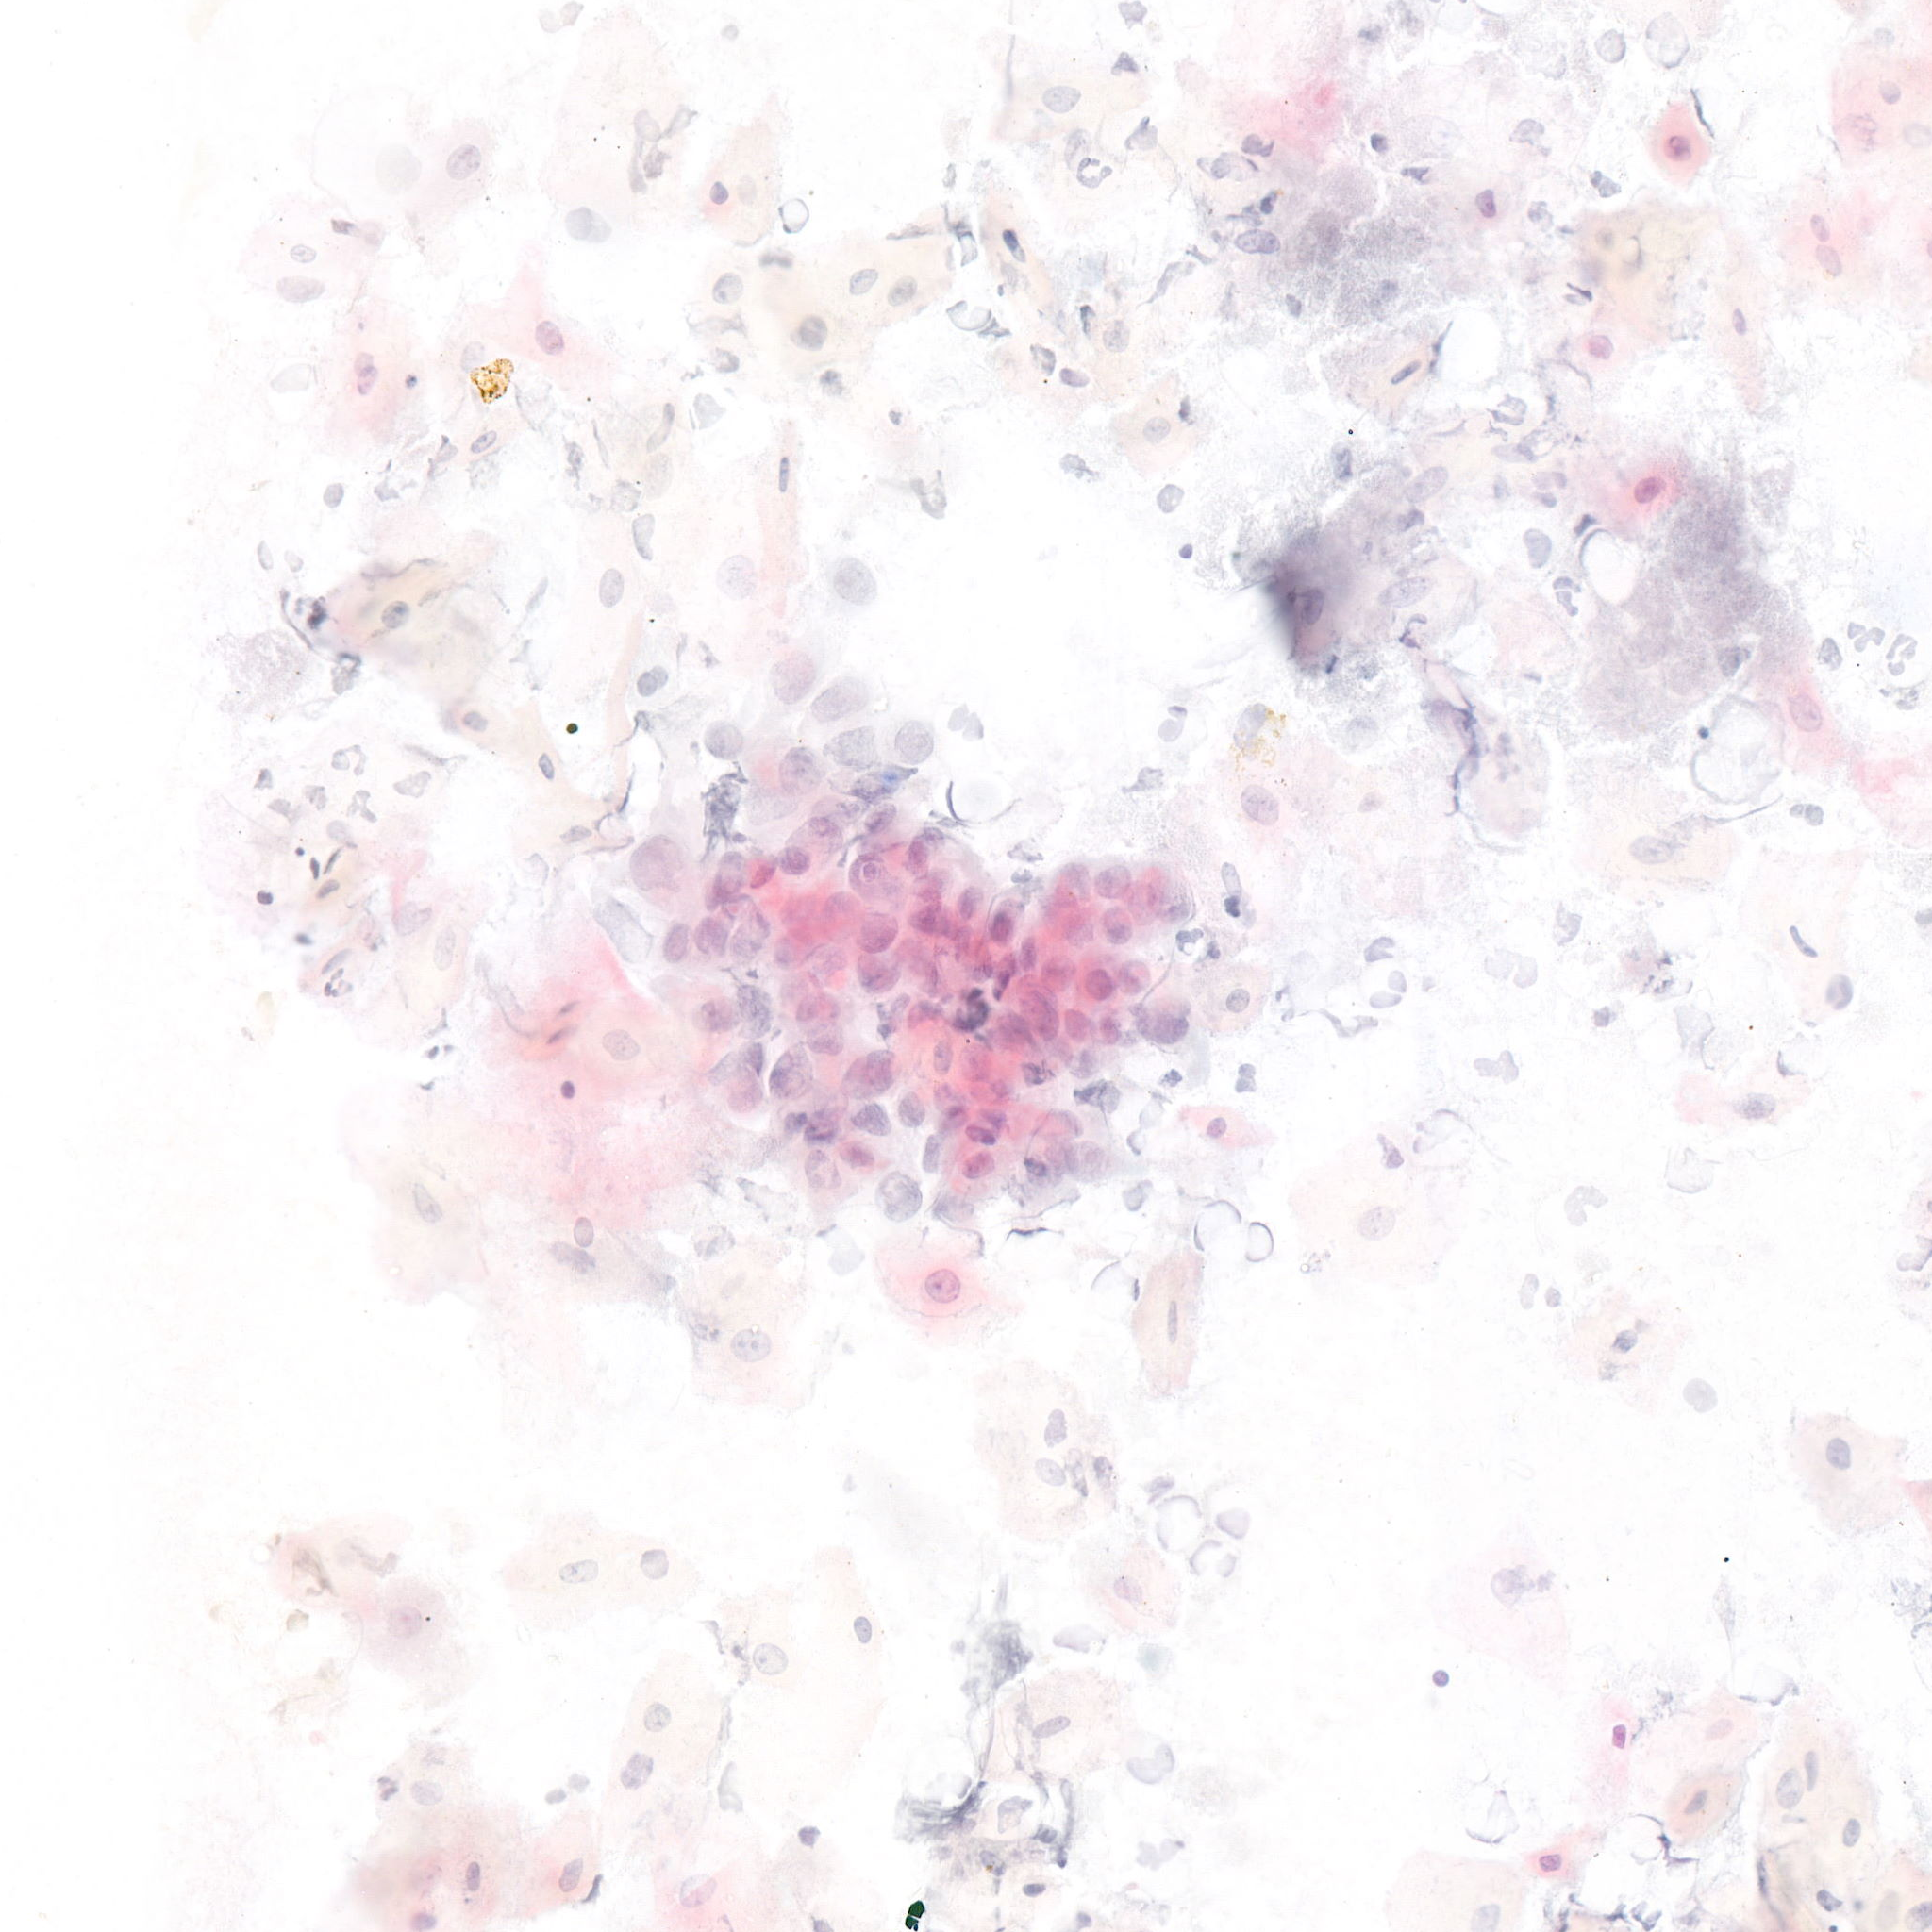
Cells brushed from the oral mucosa, Pap stain.
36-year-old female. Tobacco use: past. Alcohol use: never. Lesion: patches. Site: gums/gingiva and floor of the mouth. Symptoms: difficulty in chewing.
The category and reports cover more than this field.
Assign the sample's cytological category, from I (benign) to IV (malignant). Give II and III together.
Category II or III: mild changes up to atypical or suspicious cells, not definitely malignant.
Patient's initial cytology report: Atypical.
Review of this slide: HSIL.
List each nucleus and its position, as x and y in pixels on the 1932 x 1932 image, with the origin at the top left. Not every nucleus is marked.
Nuclei: x=919, y=858; x=793, y=859; x=762, y=874; x=724, y=882; x=1114, y=882; x=974, y=905; x=933, y=918; x=1002, y=928; x=1118, y=932; x=879, y=932; x=676, y=944; x=1029, y=955; x=972, y=957; x=1057, y=975; x=878, y=977; x=1007, y=977; x=1134, y=978; x=1099, y=985; x=1238, y=1000; x=977, y=1009; x=1040, y=1016; x=1160, y=1020; x=1077, y=1025; x=825, y=1043; x=943, y=1058; x=791, y=1072; x=872, y=1075; x=746, y=1091; x=947, y=1099